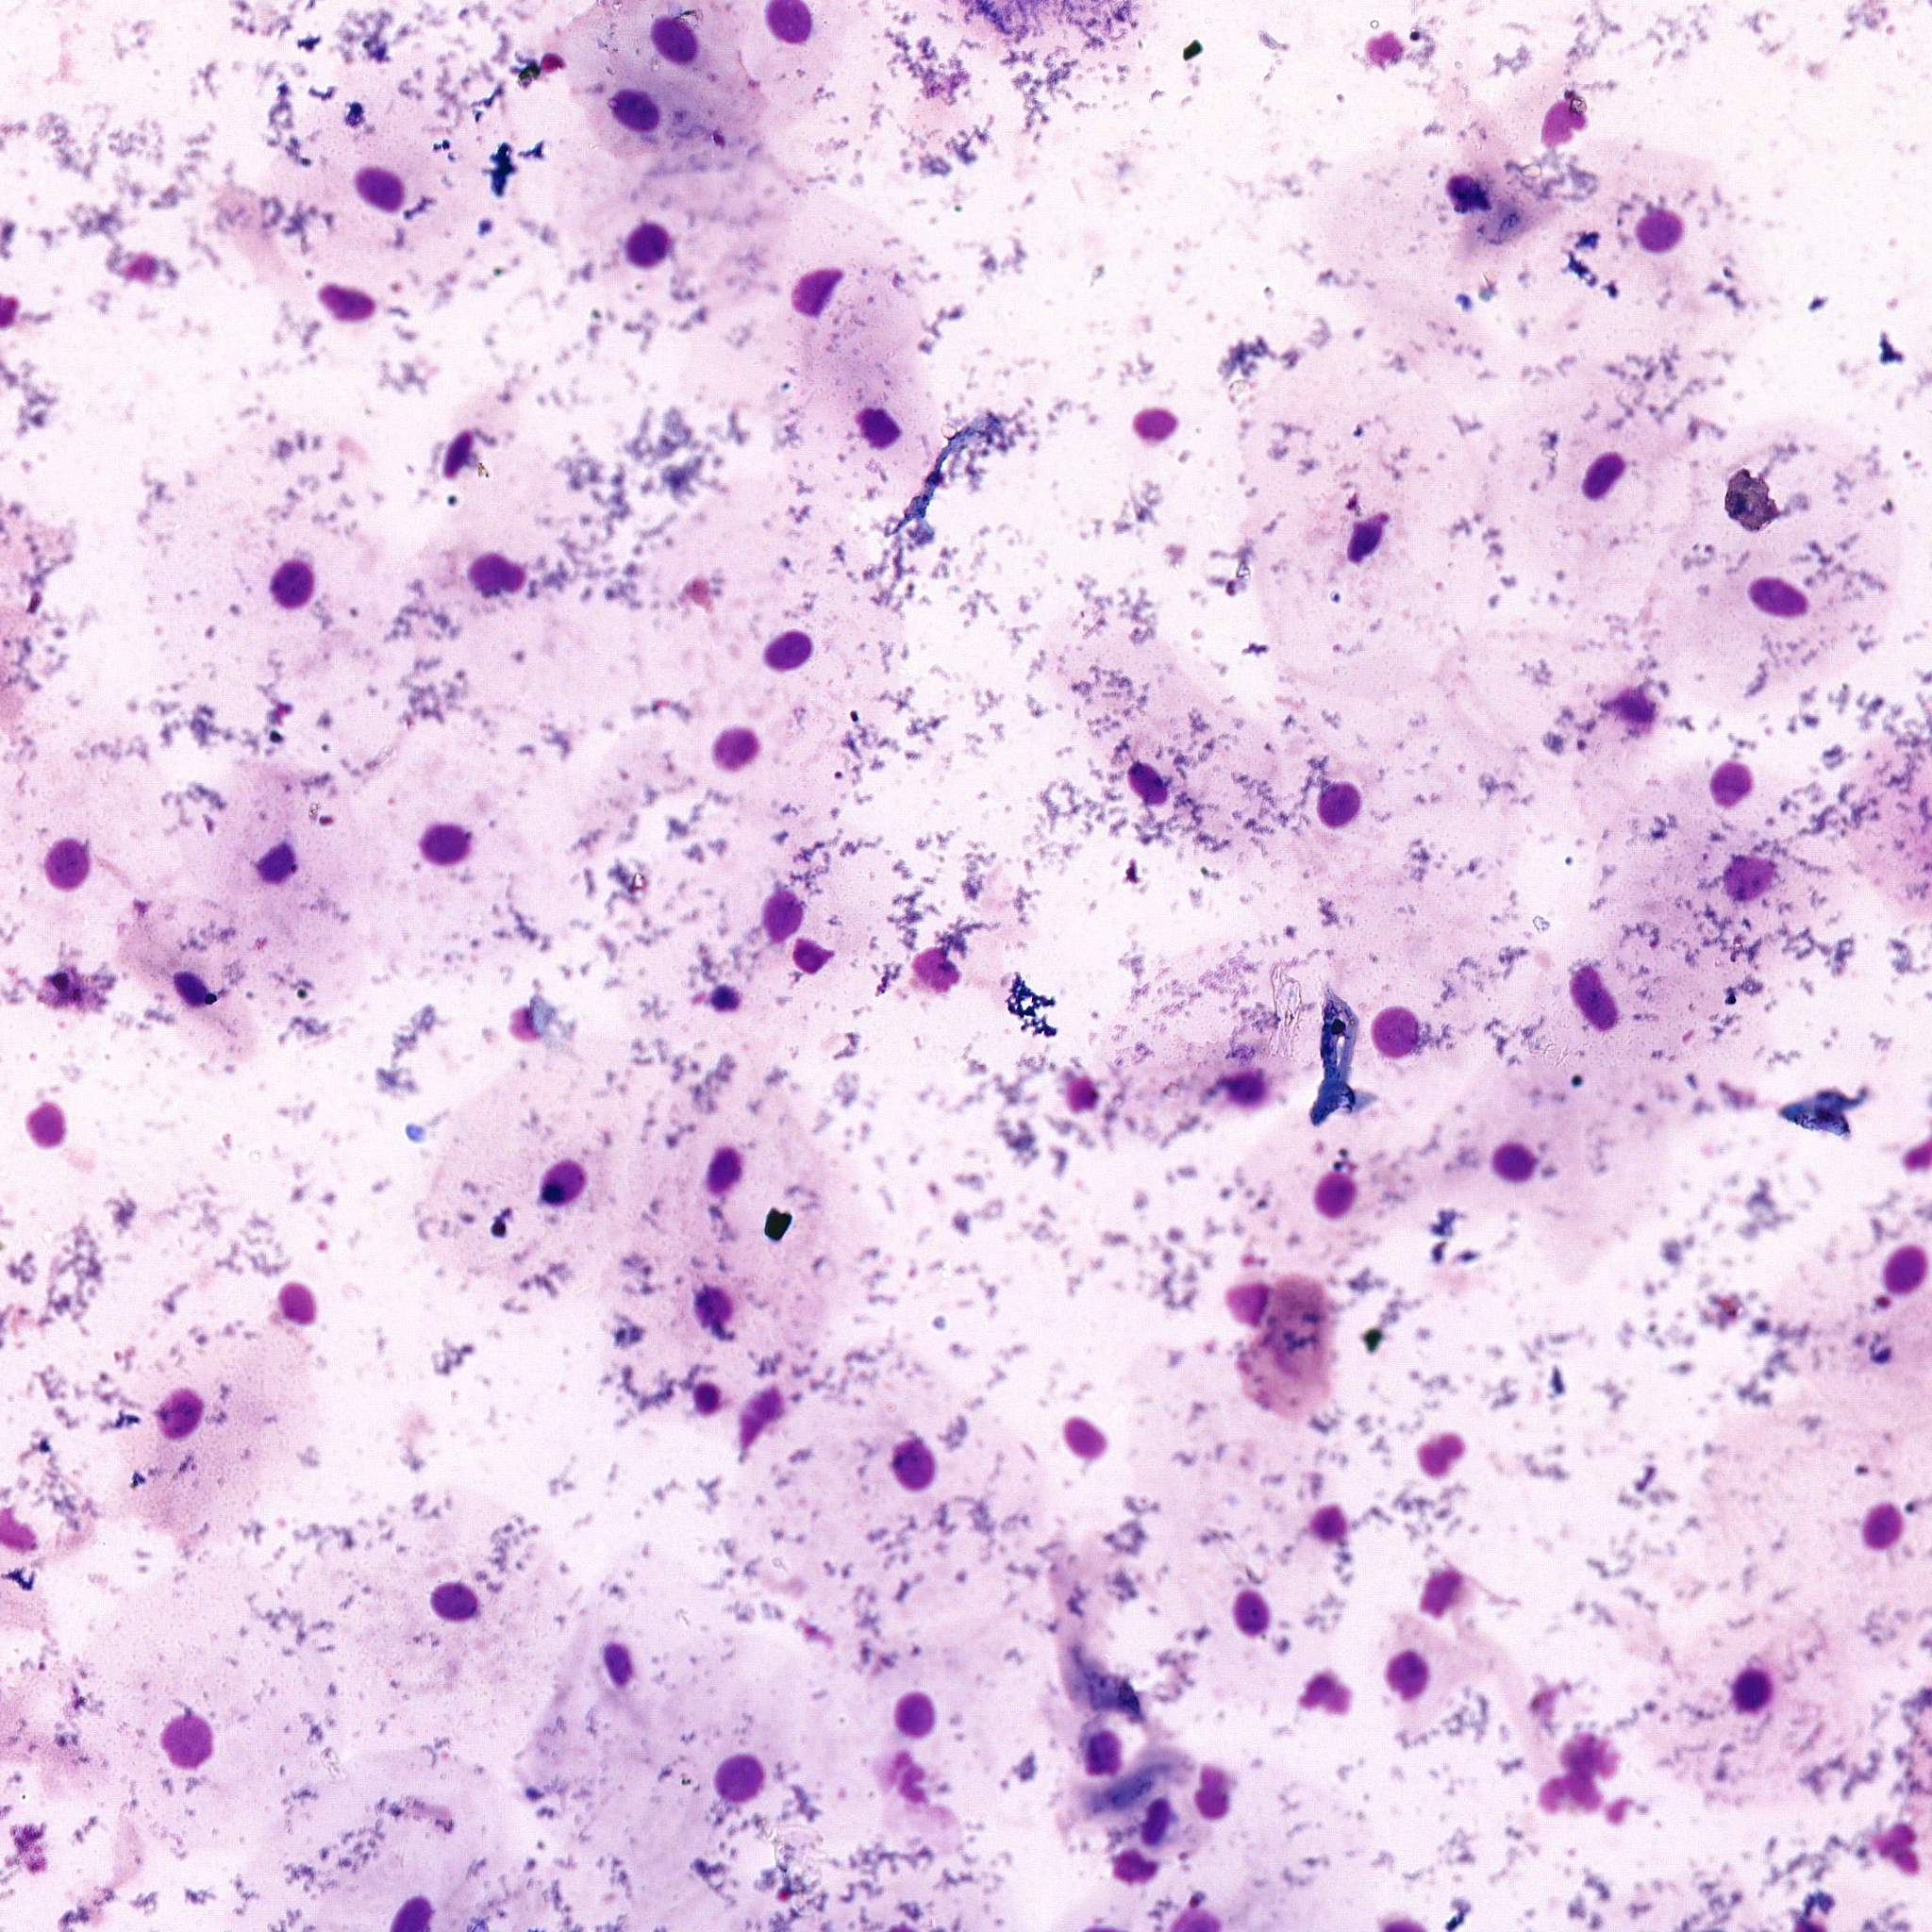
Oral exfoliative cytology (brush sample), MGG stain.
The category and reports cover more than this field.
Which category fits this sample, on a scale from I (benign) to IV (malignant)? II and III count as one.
Category I: benign squamous cells without atypia.
Original report on the patient: Normal.
Later read of this slide: Normal.
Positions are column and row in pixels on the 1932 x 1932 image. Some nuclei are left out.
Nuclei: column 790, row 22; column 675, row 40; column 634, row 109; column 379, row 188; column 1660, row 230; column 648, row 245; column 818, row 292; column 878, row 429; column 1604, row 477; column 1368, row 538; column 293, row 585; column 1777, row 597; column 788, row 650; column 736, row 749; column 1147, row 783; column 1731, row 785; column 1338, row 806; column 275, row 863; column 1749, row 878; column 783, row 915; column 1594, row 1000; column 1244, row 1088; column 1515, row 1163; column 722, row 1172; column 563, row 1184; column 1337, row 1195; column 1907, row 1270; column 715, row 1308; column 181, row 1416; column 913, row 1466; column 1330, row 1523; column 1881, row 1527; column 453, row 1602; column 1251, row 1615; column 1408, row 1676; column 1752, row 1690; column 915, row 1715; column 740, row 1780; column 412, row 1915